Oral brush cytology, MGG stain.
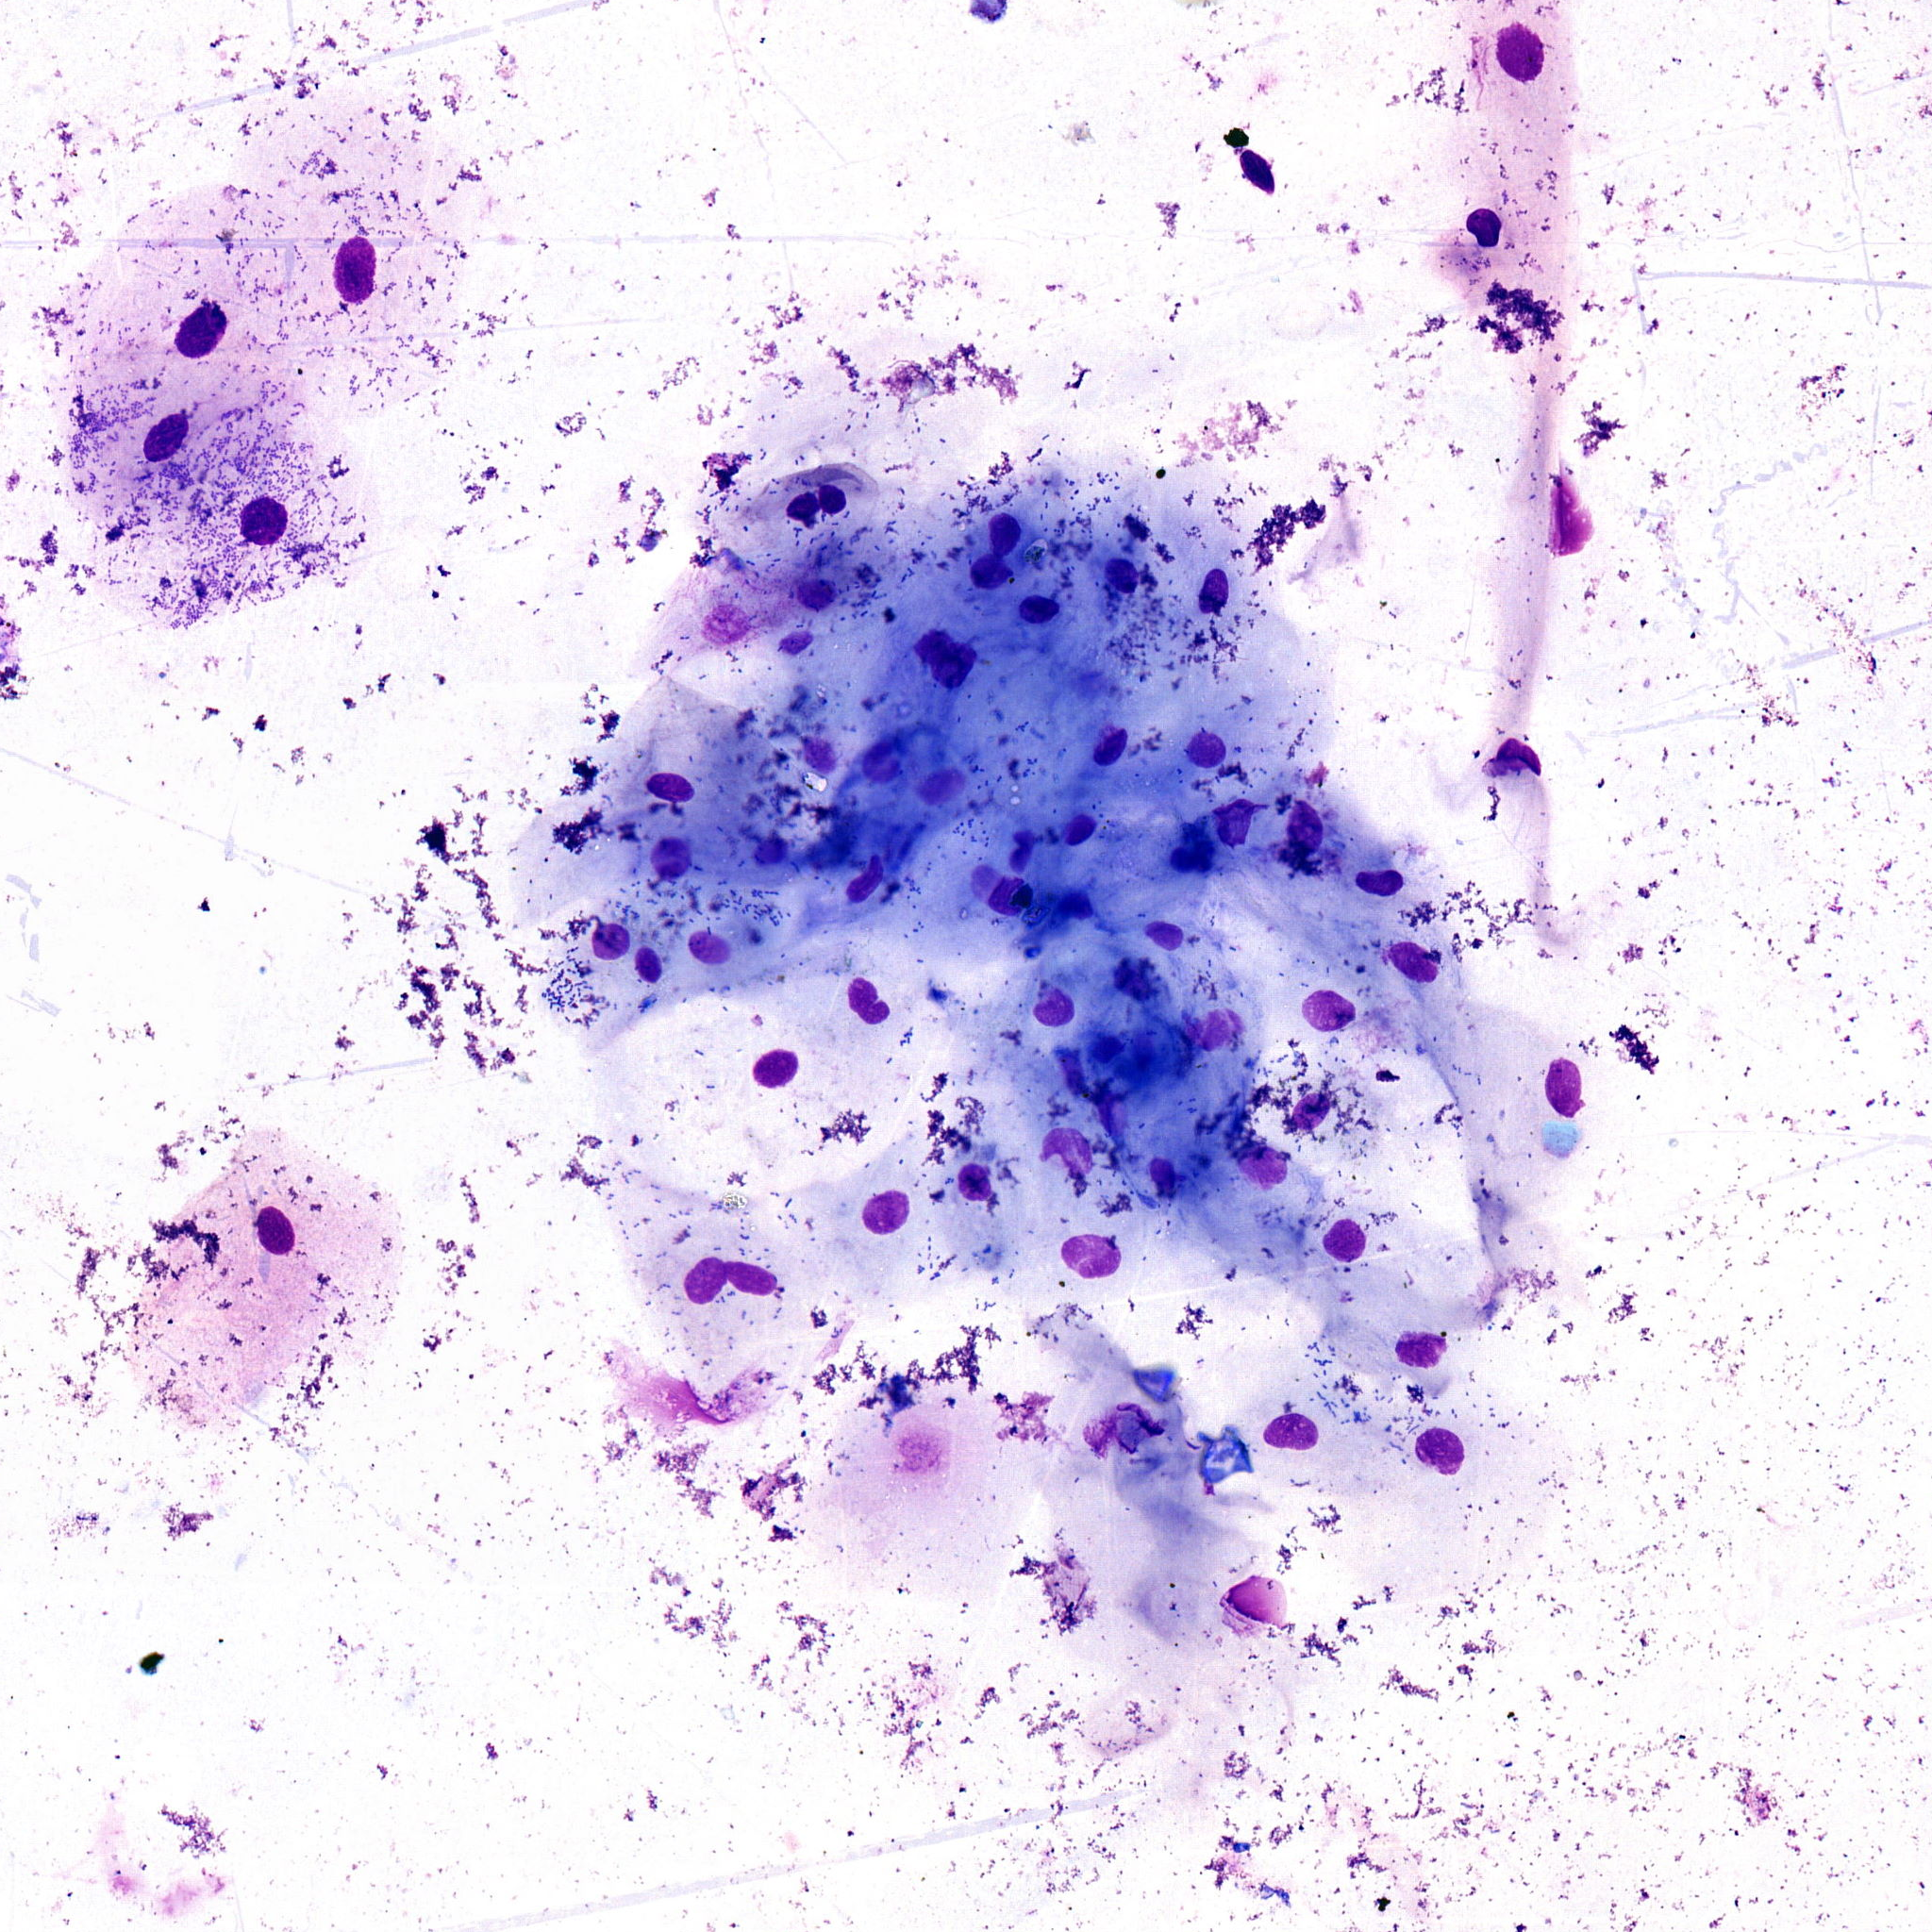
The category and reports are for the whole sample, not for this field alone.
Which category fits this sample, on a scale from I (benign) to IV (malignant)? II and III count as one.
Category I: benign squamous cells without atypia.
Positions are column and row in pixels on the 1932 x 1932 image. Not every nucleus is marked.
Nuclei: column 356, row 271; column 201, row 330; column 166, row 437; column 263, row 520; column 887, row 1213; column 276, row 1230; column 751, row 1279; column 705, row 1281
First report, for the patient: Mucous extravasation cyst.
Second report, for this slide: Normal.